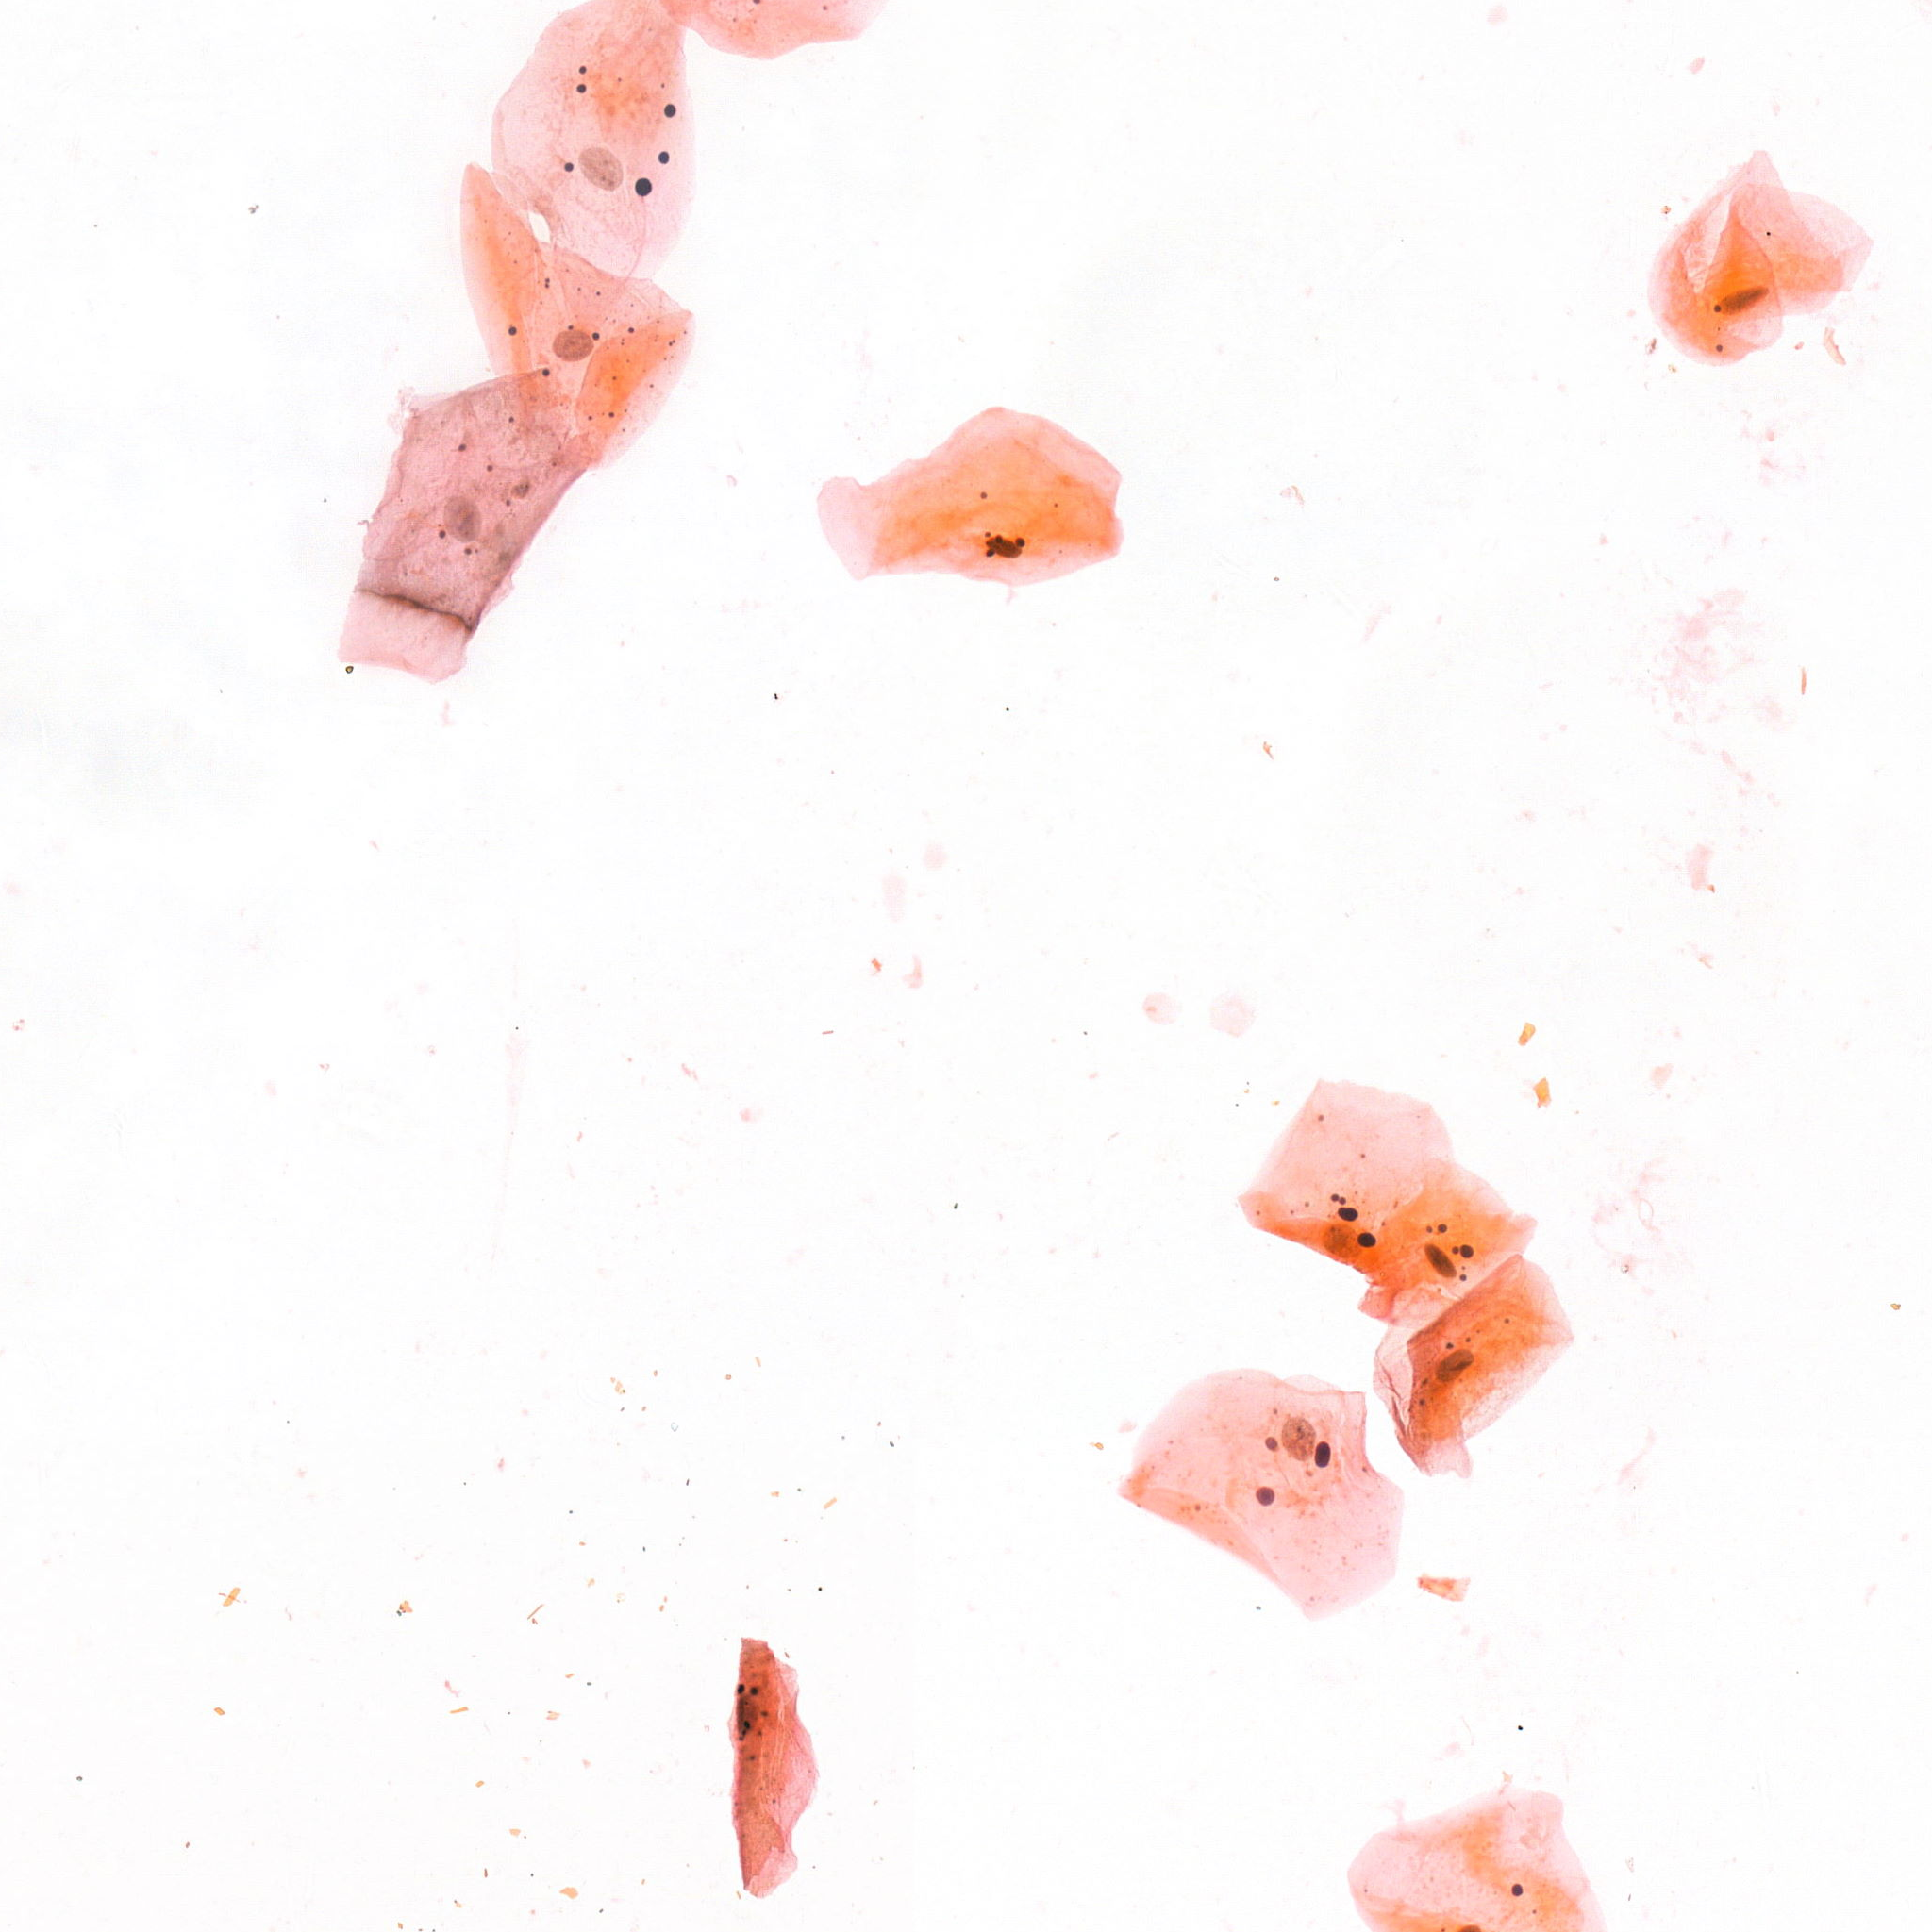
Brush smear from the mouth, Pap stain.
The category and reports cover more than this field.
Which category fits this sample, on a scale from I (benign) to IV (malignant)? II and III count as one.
Category I: benign squamous cells without atypia.
Patient's initial cytology report: Normal.
Review of this slide: Normal.
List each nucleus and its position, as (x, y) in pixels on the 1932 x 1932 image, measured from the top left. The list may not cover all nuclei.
Nuclei: (601, 168); (1740, 300); (572, 346); (1005, 548); (1342, 1241); (1441, 1261); (1455, 1366); (1299, 1440)